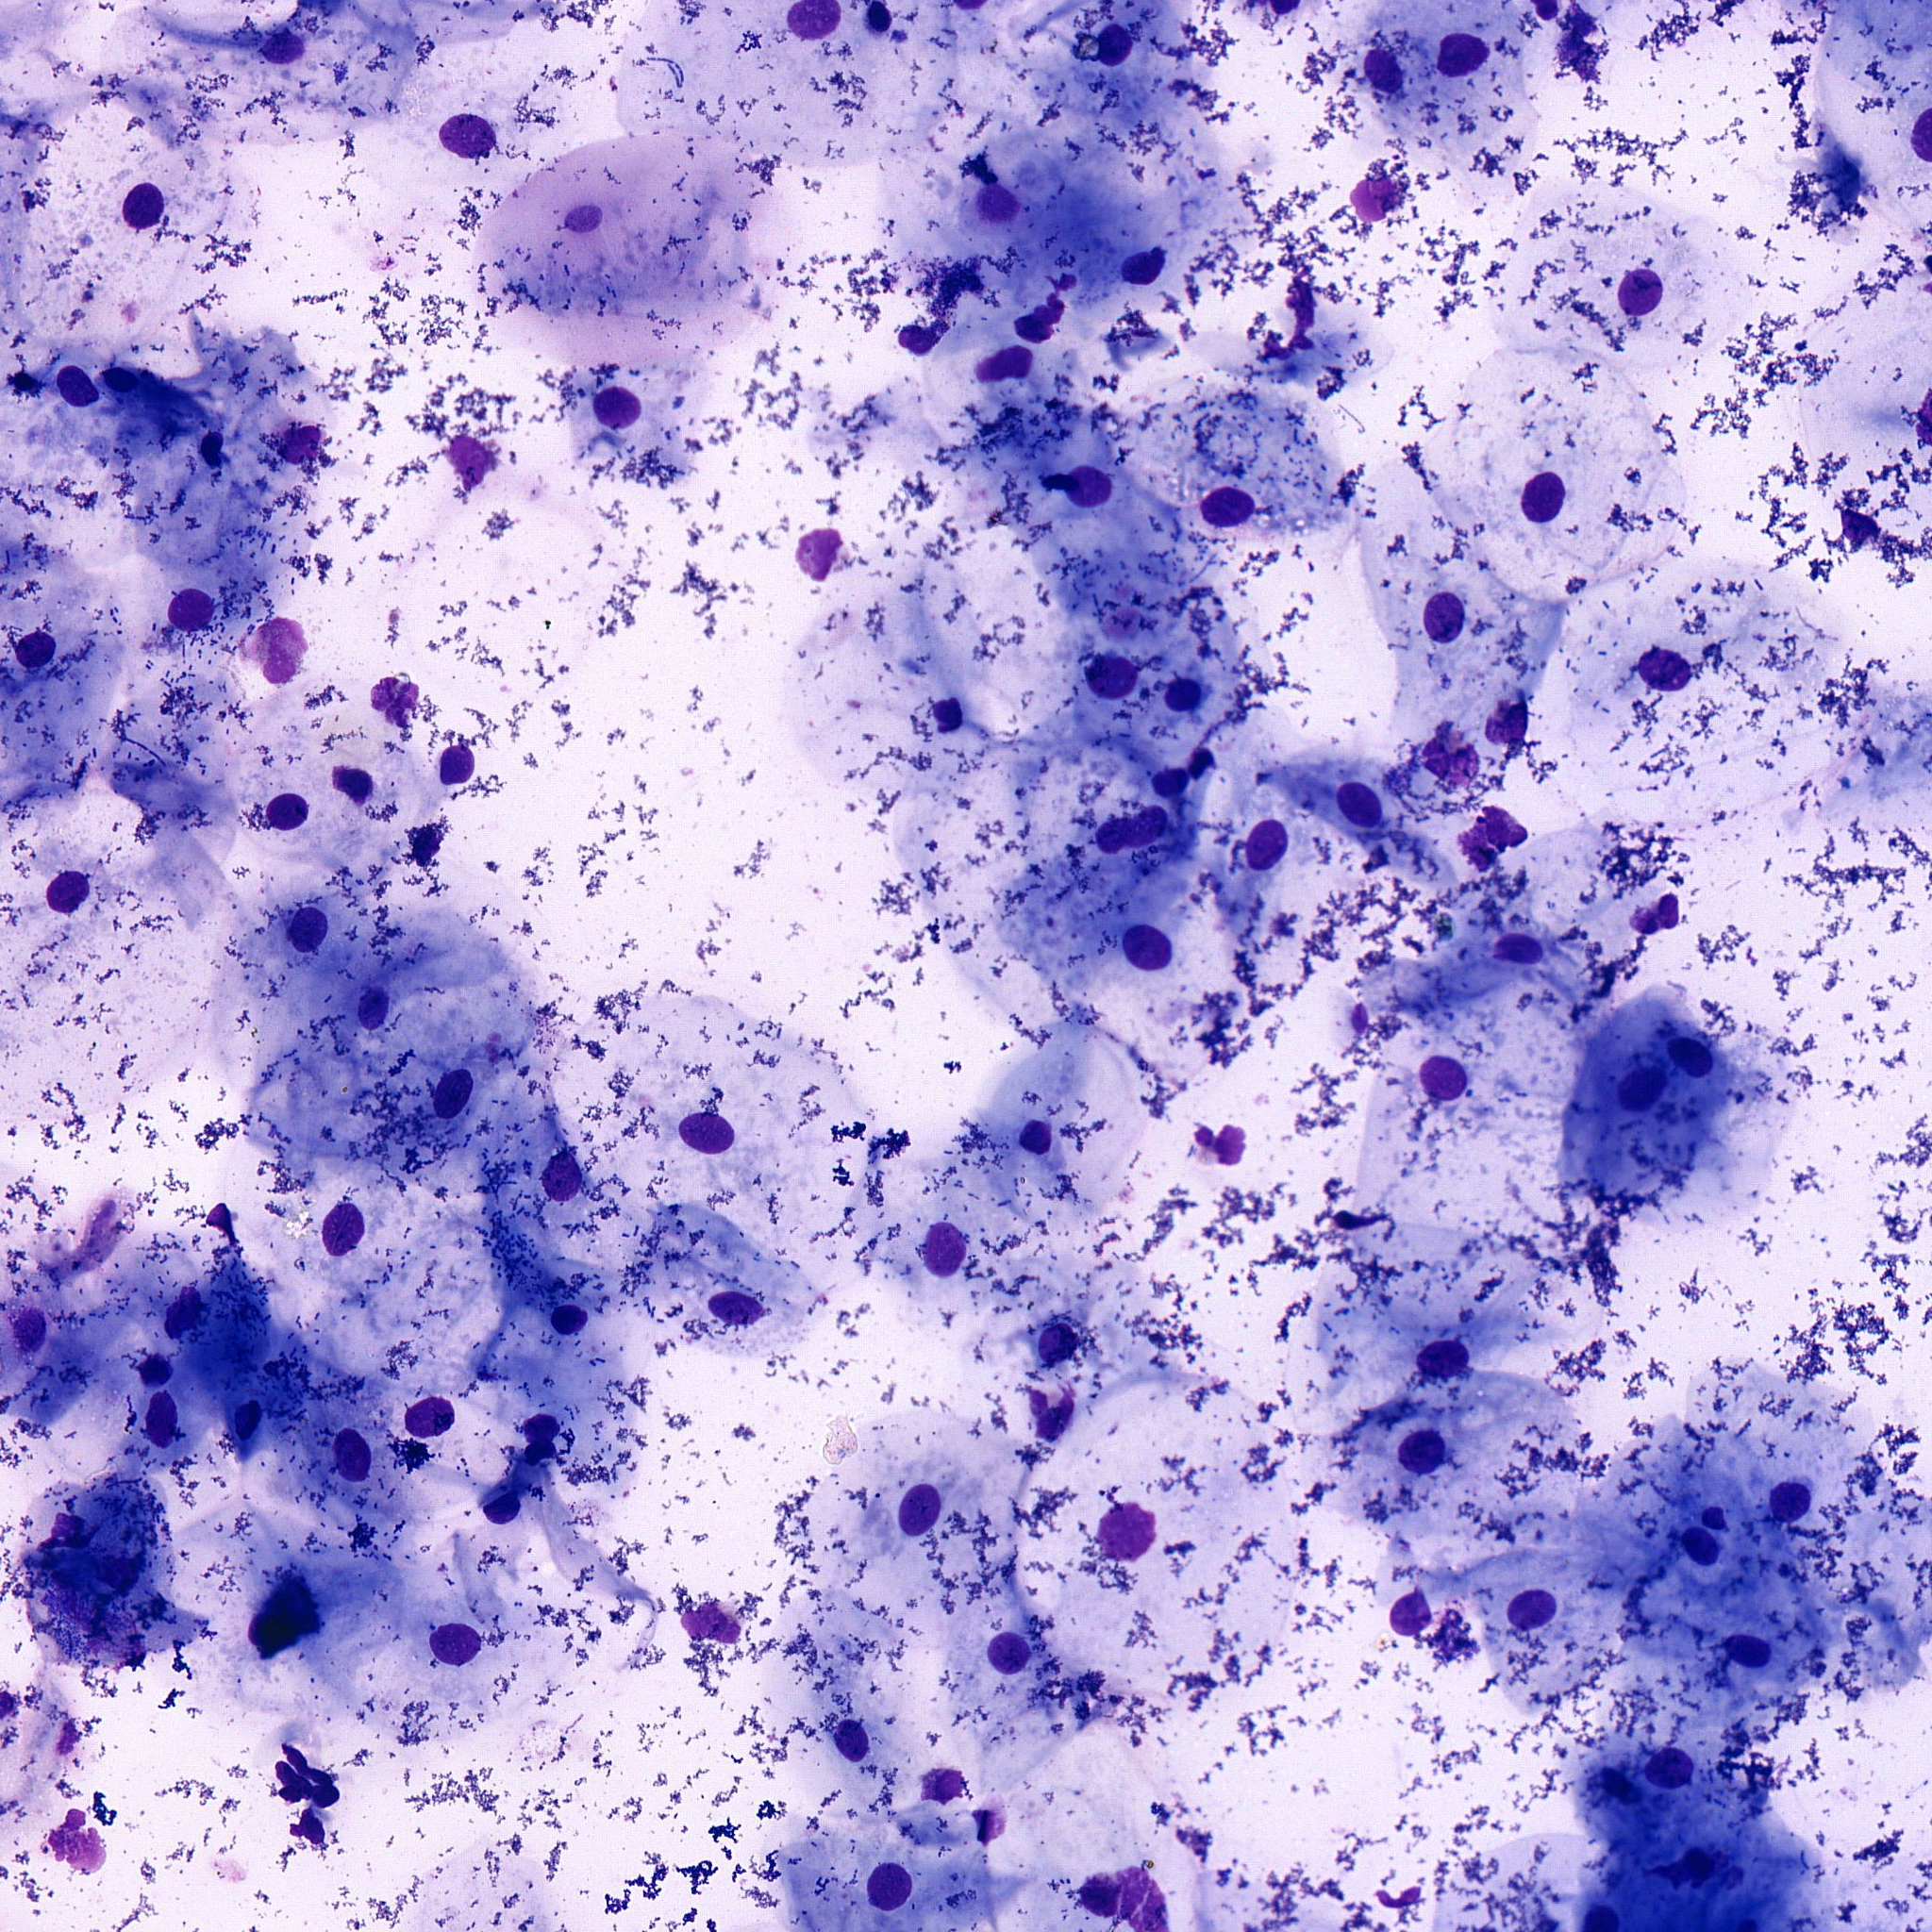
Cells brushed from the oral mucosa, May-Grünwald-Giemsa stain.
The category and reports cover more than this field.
Cytological category of the sample: I of IV, benign squamous cells without atypia.
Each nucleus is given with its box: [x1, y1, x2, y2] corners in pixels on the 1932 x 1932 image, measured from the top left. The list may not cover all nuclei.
Nuclei: [1530, 0, 1559, 21]; [865, 1, 893, 34]; [787, 0, 842, 42]; [1098, 23, 1133, 68]; [261, 33, 305, 67]; [1437, 31, 1491, 78]; [1364, 47, 1402, 95]; [1911, 107, 1932, 161]; [441, 114, 496, 159]; [976, 183, 1020, 226]; [123, 184, 166, 230]; [563, 204, 604, 233]; [1617, 268, 1665, 317]; [972, 344, 1033, 385]; [100, 368, 137, 393]; [56, 366, 100, 408]; [592, 387, 641, 429]; [1066, 465, 1112, 509]; [1521, 471, 1565, 524]; [1202, 488, 1254, 527]; [1840, 508, 1880, 554]; [167, 588, 213, 632]; [1424, 591, 1466, 643]; [16, 630, 57, 669]; [1640, 649, 1692, 691]; [1083, 656, 1137, 702]; [1163, 677, 1202, 712]; [930, 696, 965, 734]; [1424, 732, 1477, 784]; [333, 769, 371, 803]; [1337, 782, 1381, 827]; [266, 793, 308, 830]; [1095, 806, 1169, 855]; [1246, 819, 1287, 872]; [45, 871, 91, 914]; [290, 905, 327, 954]; [1123, 923, 1175, 973]; [1491, 931, 1545, 966]; [358, 987, 389, 1031]; [1666, 1036, 1714, 1078]; [1419, 1056, 1467, 1101]; [1617, 1067, 1666, 1112]; [433, 1068, 473, 1120]; [680, 1111, 735, 1154]; [1019, 1119, 1052, 1155]; [541, 1151, 581, 1203]; [322, 1203, 364, 1257]; [924, 1222, 966, 1279]; [708, 1291, 765, 1325]; [552, 1304, 588, 1335]; [16, 1307, 47, 1354]; [1037, 1323, 1078, 1365]; [1415, 1340, 1470, 1380]; [404, 1395, 455, 1441]; [146, 1390, 177, 1448]; [235, 1399, 262, 1441]; [1397, 1430, 1446, 1476]; [331, 1428, 371, 1481]; [1770, 1480, 1812, 1523]; [482, 1489, 521, 1525]; [897, 1483, 942, 1538]; [1100, 1503, 1155, 1564]; [1682, 1526, 1720, 1567]; [1508, 1589, 1556, 1631]; [1390, 1589, 1431, 1636]; [429, 1624, 481, 1665]; [1722, 1632, 1772, 1669]; [989, 1633, 1030, 1675]; [834, 1721, 869, 1763]; [1644, 1746, 1695, 1789]; [867, 1862, 910, 1911]; [1583, 1907, 1620, 1932]
Original report on the patient: Normal.
Later read of this slide: Normal.